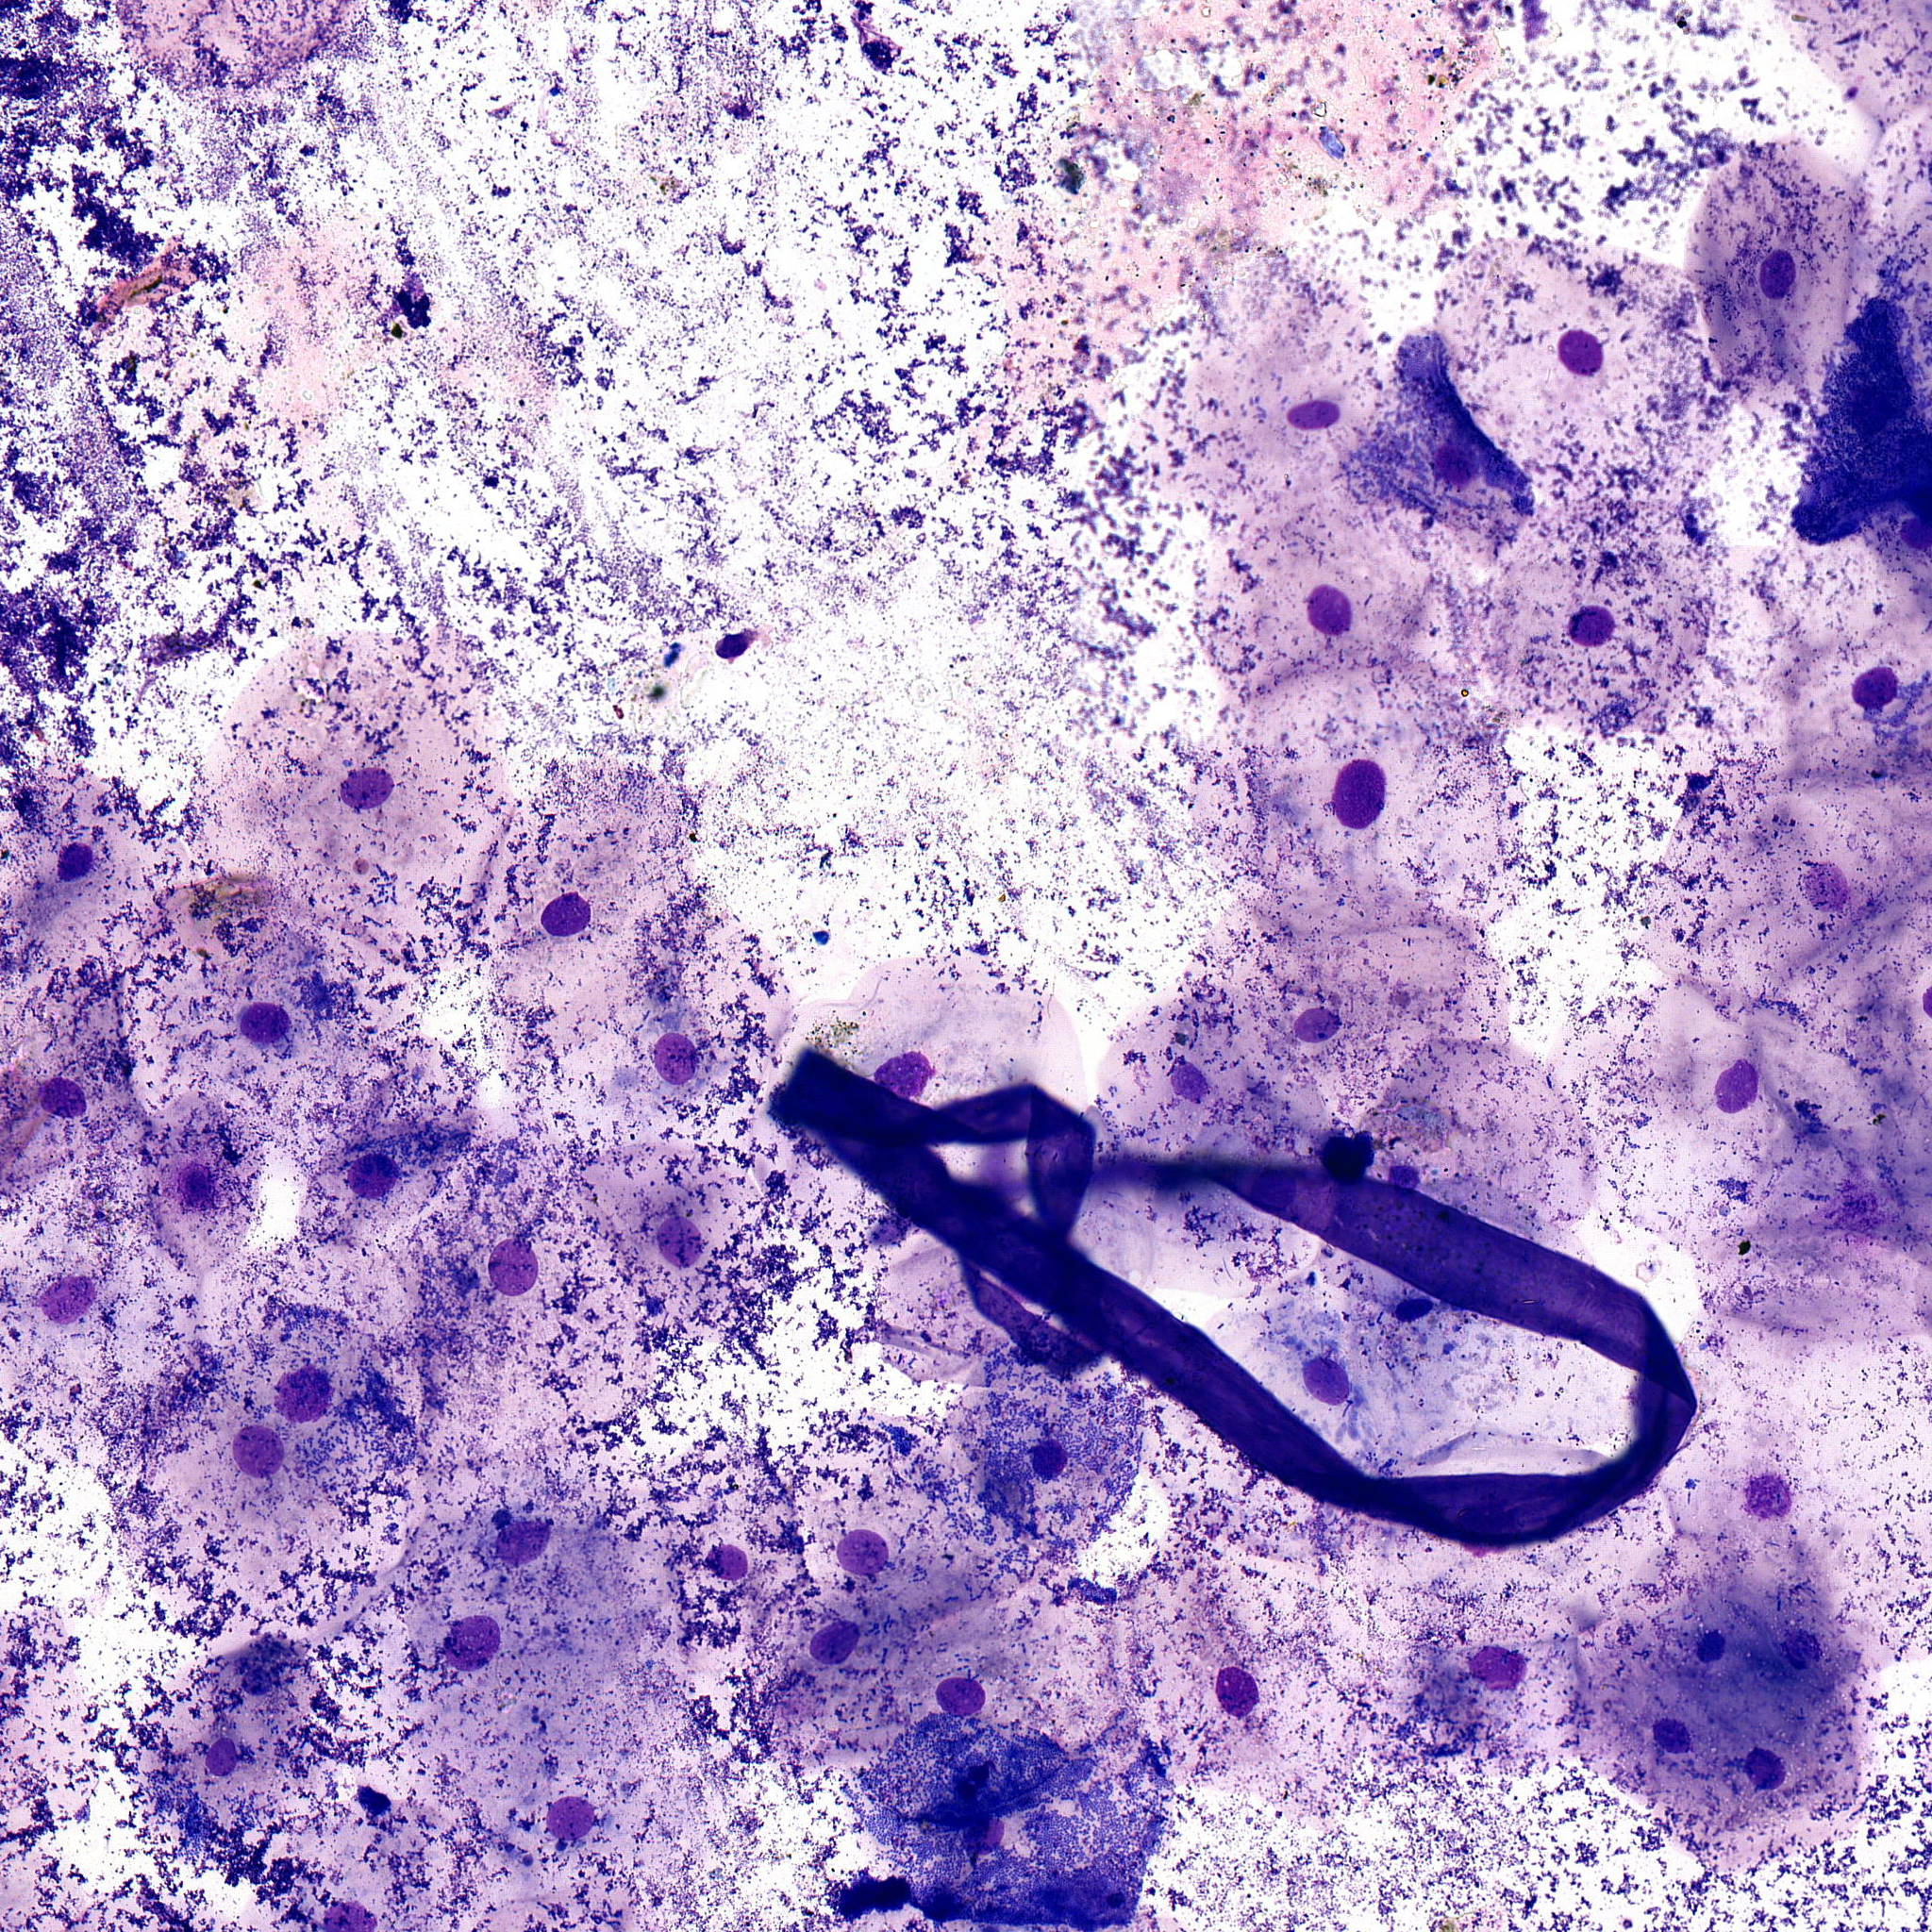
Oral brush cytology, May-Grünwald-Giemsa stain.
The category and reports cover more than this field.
Cytological category of the sample: I of IV, normal or benign squamous epithelial cells, no cytological atypia.
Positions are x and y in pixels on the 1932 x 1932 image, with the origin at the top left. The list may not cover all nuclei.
Nuclei: x=1778, y=275; x=1580, y=352; x=1313, y=416; x=1457, y=464; x=1916, y=534; x=1329, y=609; x=1591, y=627; x=1875, y=688; x=366, y=788; x=1358, y=794; x=76, y=862; x=1827, y=888; x=566, y=913; x=266, y=1022; x=1317, y=1026; x=676, y=1059; x=904, y=1078; x=1191, y=1083; x=1737, y=1085; x=63, y=1098; x=372, y=1176; x=196, y=1186; x=680, y=1242; x=514, y=1266; x=68, y=1300; x=1326, y=1382; x=303, y=1397; x=258, y=1451; x=1049, y=1460; x=1768, y=1497; x=521, y=1541; x=863, y=1552; x=728, y=1562; x=834, y=1642; x=472, y=1643; x=1803, y=1647; x=1710, y=1648; x=1499, y=1668; x=1237, y=1692; x=961, y=1697; x=1672, y=1736; x=221, y=1757; x=1766, y=1769; x=571, y=1819; x=350, y=1916
Patient's initial cytology report: Normal.
Review of this slide: NILM.